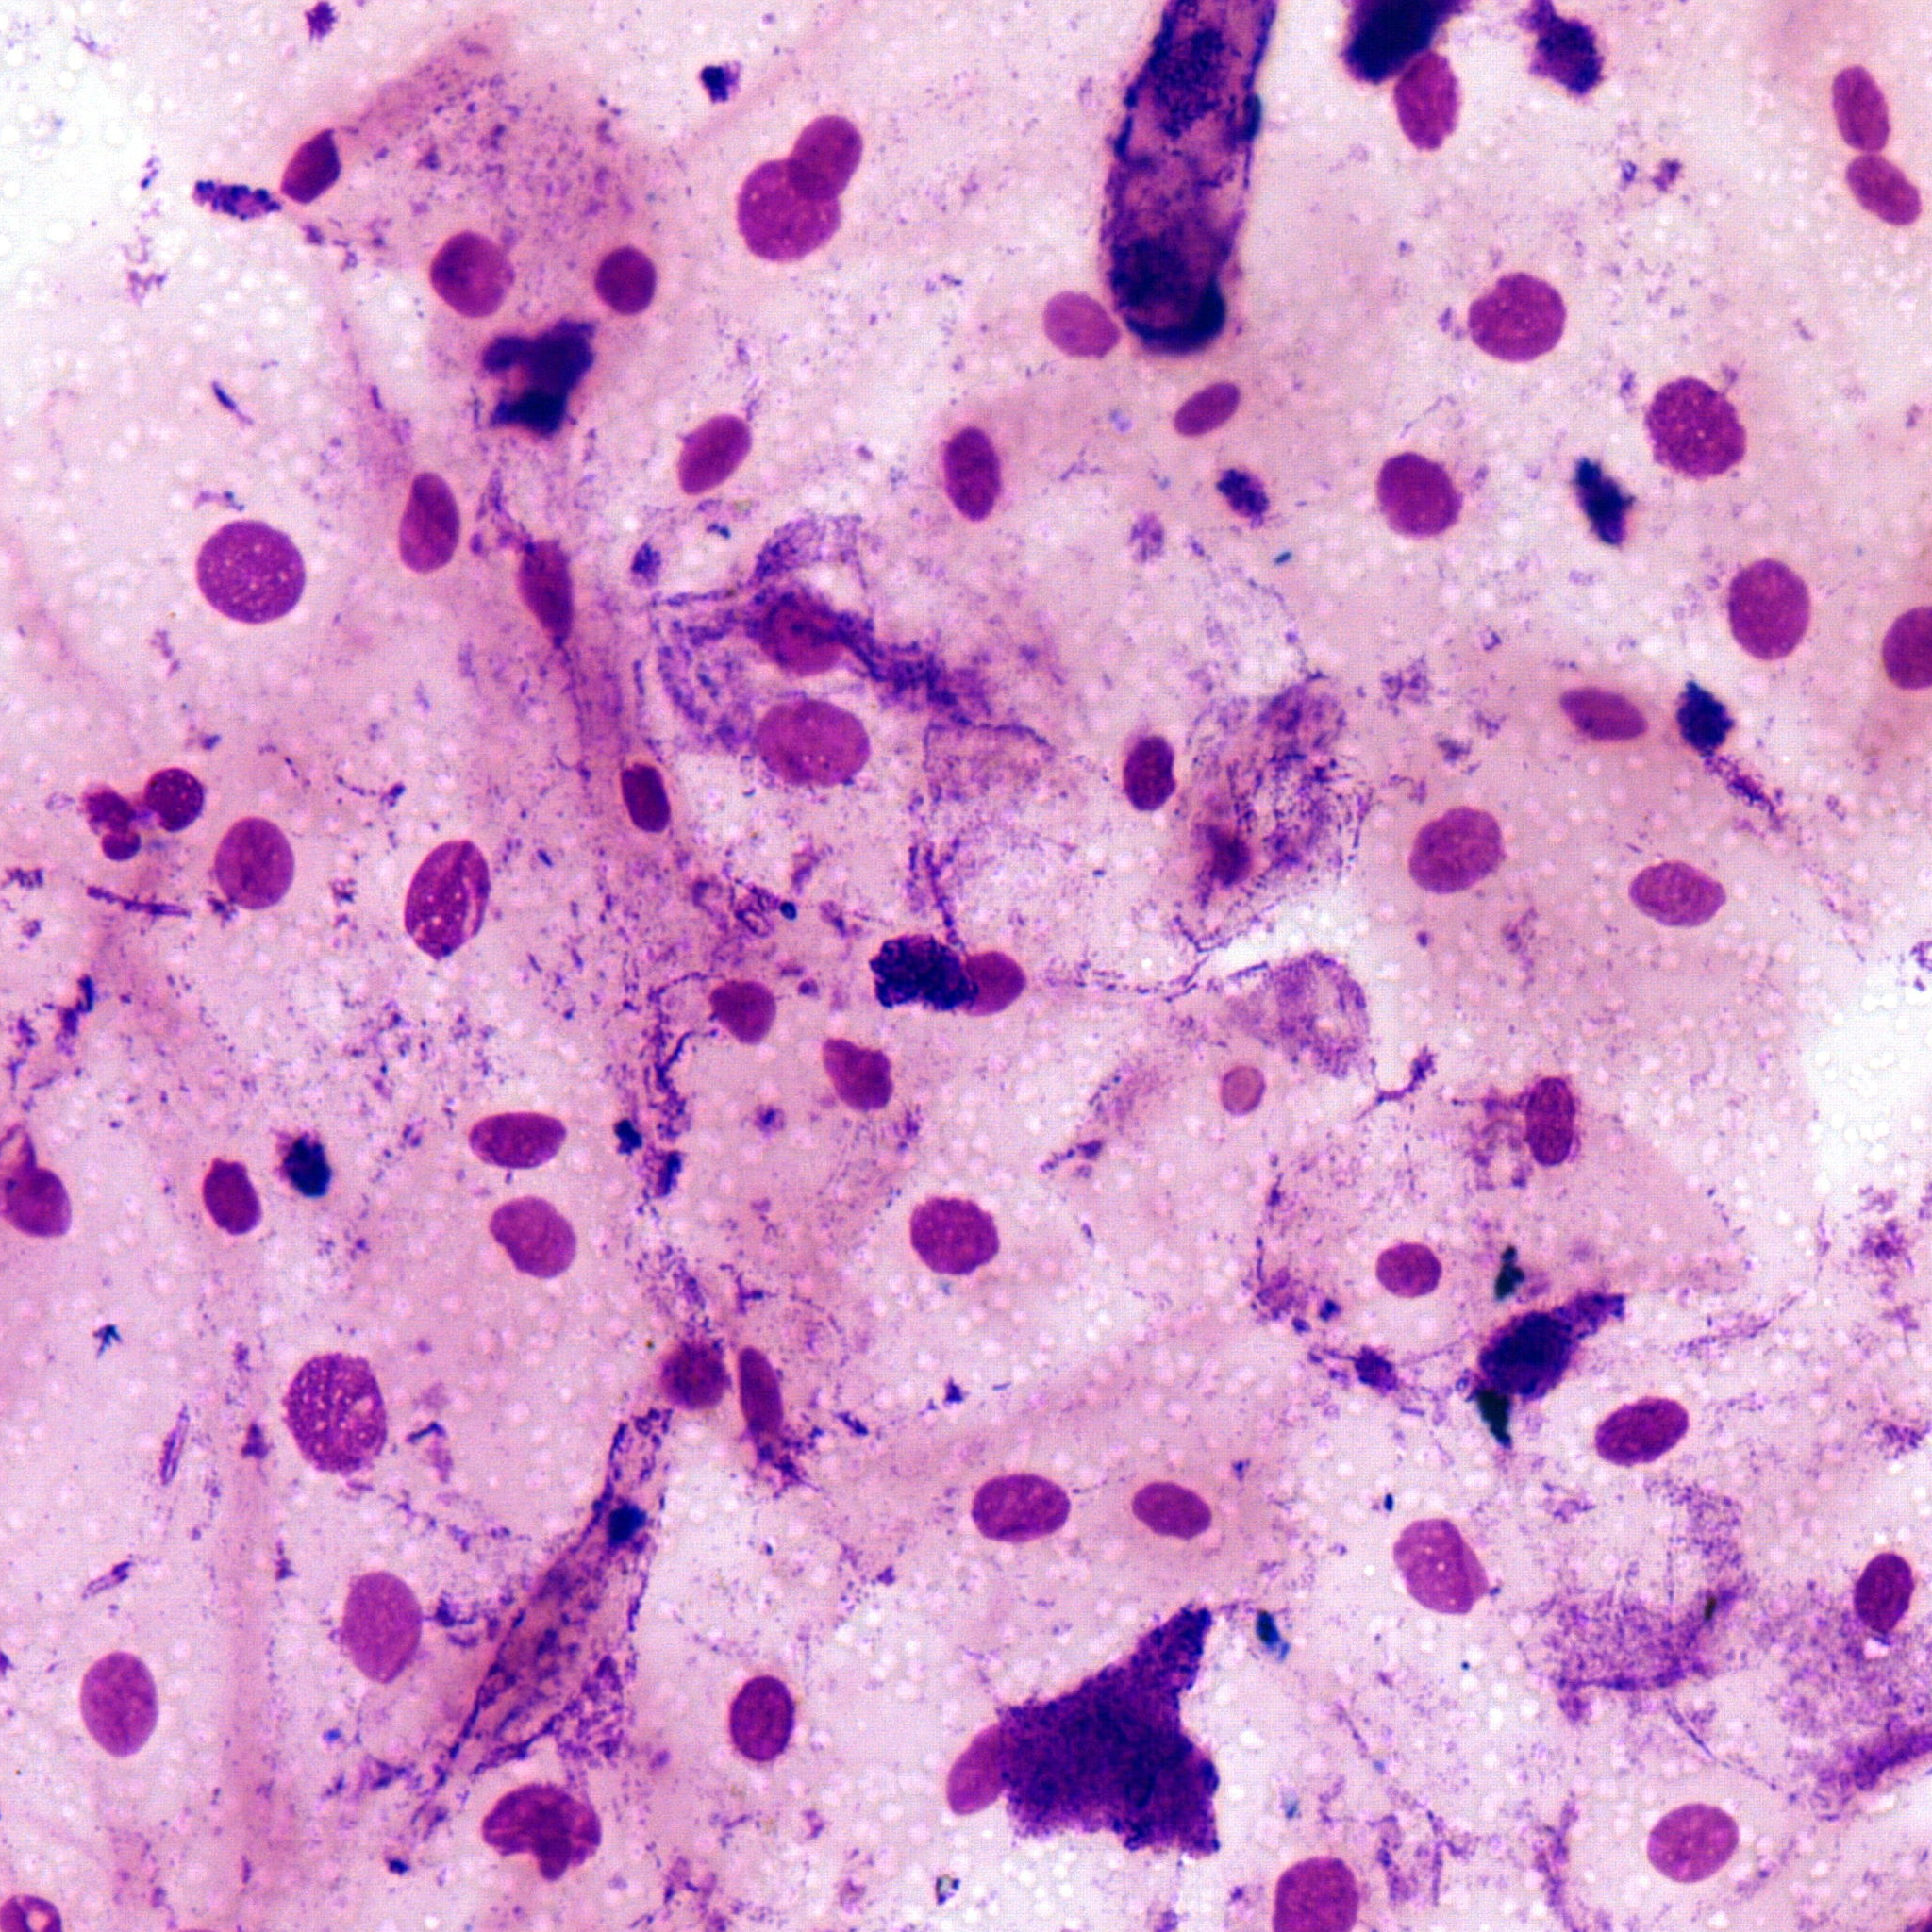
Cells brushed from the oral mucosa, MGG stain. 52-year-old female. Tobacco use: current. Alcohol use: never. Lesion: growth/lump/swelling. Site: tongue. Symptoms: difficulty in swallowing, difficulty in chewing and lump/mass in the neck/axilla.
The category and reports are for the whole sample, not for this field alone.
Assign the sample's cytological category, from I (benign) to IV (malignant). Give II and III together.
Category I: benign squamous cells without atypia.
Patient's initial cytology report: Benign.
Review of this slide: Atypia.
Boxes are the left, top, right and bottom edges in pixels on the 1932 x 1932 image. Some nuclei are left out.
Nuclei: left=305, top=0, right=338, bottom=41; left=1392, top=49, right=1459, bottom=149; left=1832, top=66, right=1890, bottom=152; left=789, top=115, right=864, bottom=201; left=281, top=128, right=341, bottom=203; left=1845, top=153, right=1921, bottom=225; left=739, top=159, right=840, bottom=260; left=429, top=231, right=514, bottom=317; left=594, top=246, right=657, bottom=314; left=1467, top=273, right=1566, bottom=361; left=1043, top=292, right=1118, bottom=357; left=1175, top=383, right=1237, bottom=435; left=1644, top=376, right=1745, bottom=478; left=675, top=413, right=751, bottom=494; left=941, top=426, right=1002, bottom=521; left=1375, top=452, right=1462, bottom=537; left=398, top=472, right=459, bottom=572; left=195, top=520, right=305, bottom=624; left=517, top=540, right=573, bottom=643; left=1726, top=558, right=1809, bottom=659; left=1560, top=687, right=1647, bottom=741; left=753, top=698, right=870, bottom=786; left=1122, top=735, right=1175, bottom=810; left=621, top=766, right=668, bottom=832; left=1408, top=807, right=1505, bottom=893; left=212, top=817, right=294, bottom=908; left=1629, top=861, right=1725, bottom=926; left=404, top=840, right=490, bottom=958; left=964, top=950, right=1025, bottom=1015; left=708, top=980, right=775, bottom=1043; left=822, top=1038, right=892, bottom=1111; left=1221, top=1066, right=1262, bottom=1111; left=1522, top=1076, right=1580, bottom=1165; left=469, top=1111, right=566, bottom=1170; left=201, top=1158, right=261, bottom=1234; left=0, top=1158, right=71, bottom=1236; left=909, top=1196, right=999, bottom=1275; left=489, top=1196, right=575, bottom=1277; left=1375, top=1241, right=1441, bottom=1298; left=658, top=1340, right=729, bottom=1409; left=282, top=1353, right=387, bottom=1474; left=1594, top=1396, right=1689, bottom=1465; left=971, top=1473, right=1070, bottom=1543; left=1131, top=1481, right=1212, bottom=1539; left=1392, top=1518, right=1489, bottom=1613; left=1853, top=1552, right=1915, bottom=1639; left=338, top=1572, right=423, bottom=1682; left=79, top=1651, right=158, bottom=1757; left=727, top=1674, right=795, bottom=1762; left=946, top=1723, right=1002, bottom=1814; left=1646, top=1803, right=1739, bottom=1882; left=1273, top=1859, right=1357, bottom=1932